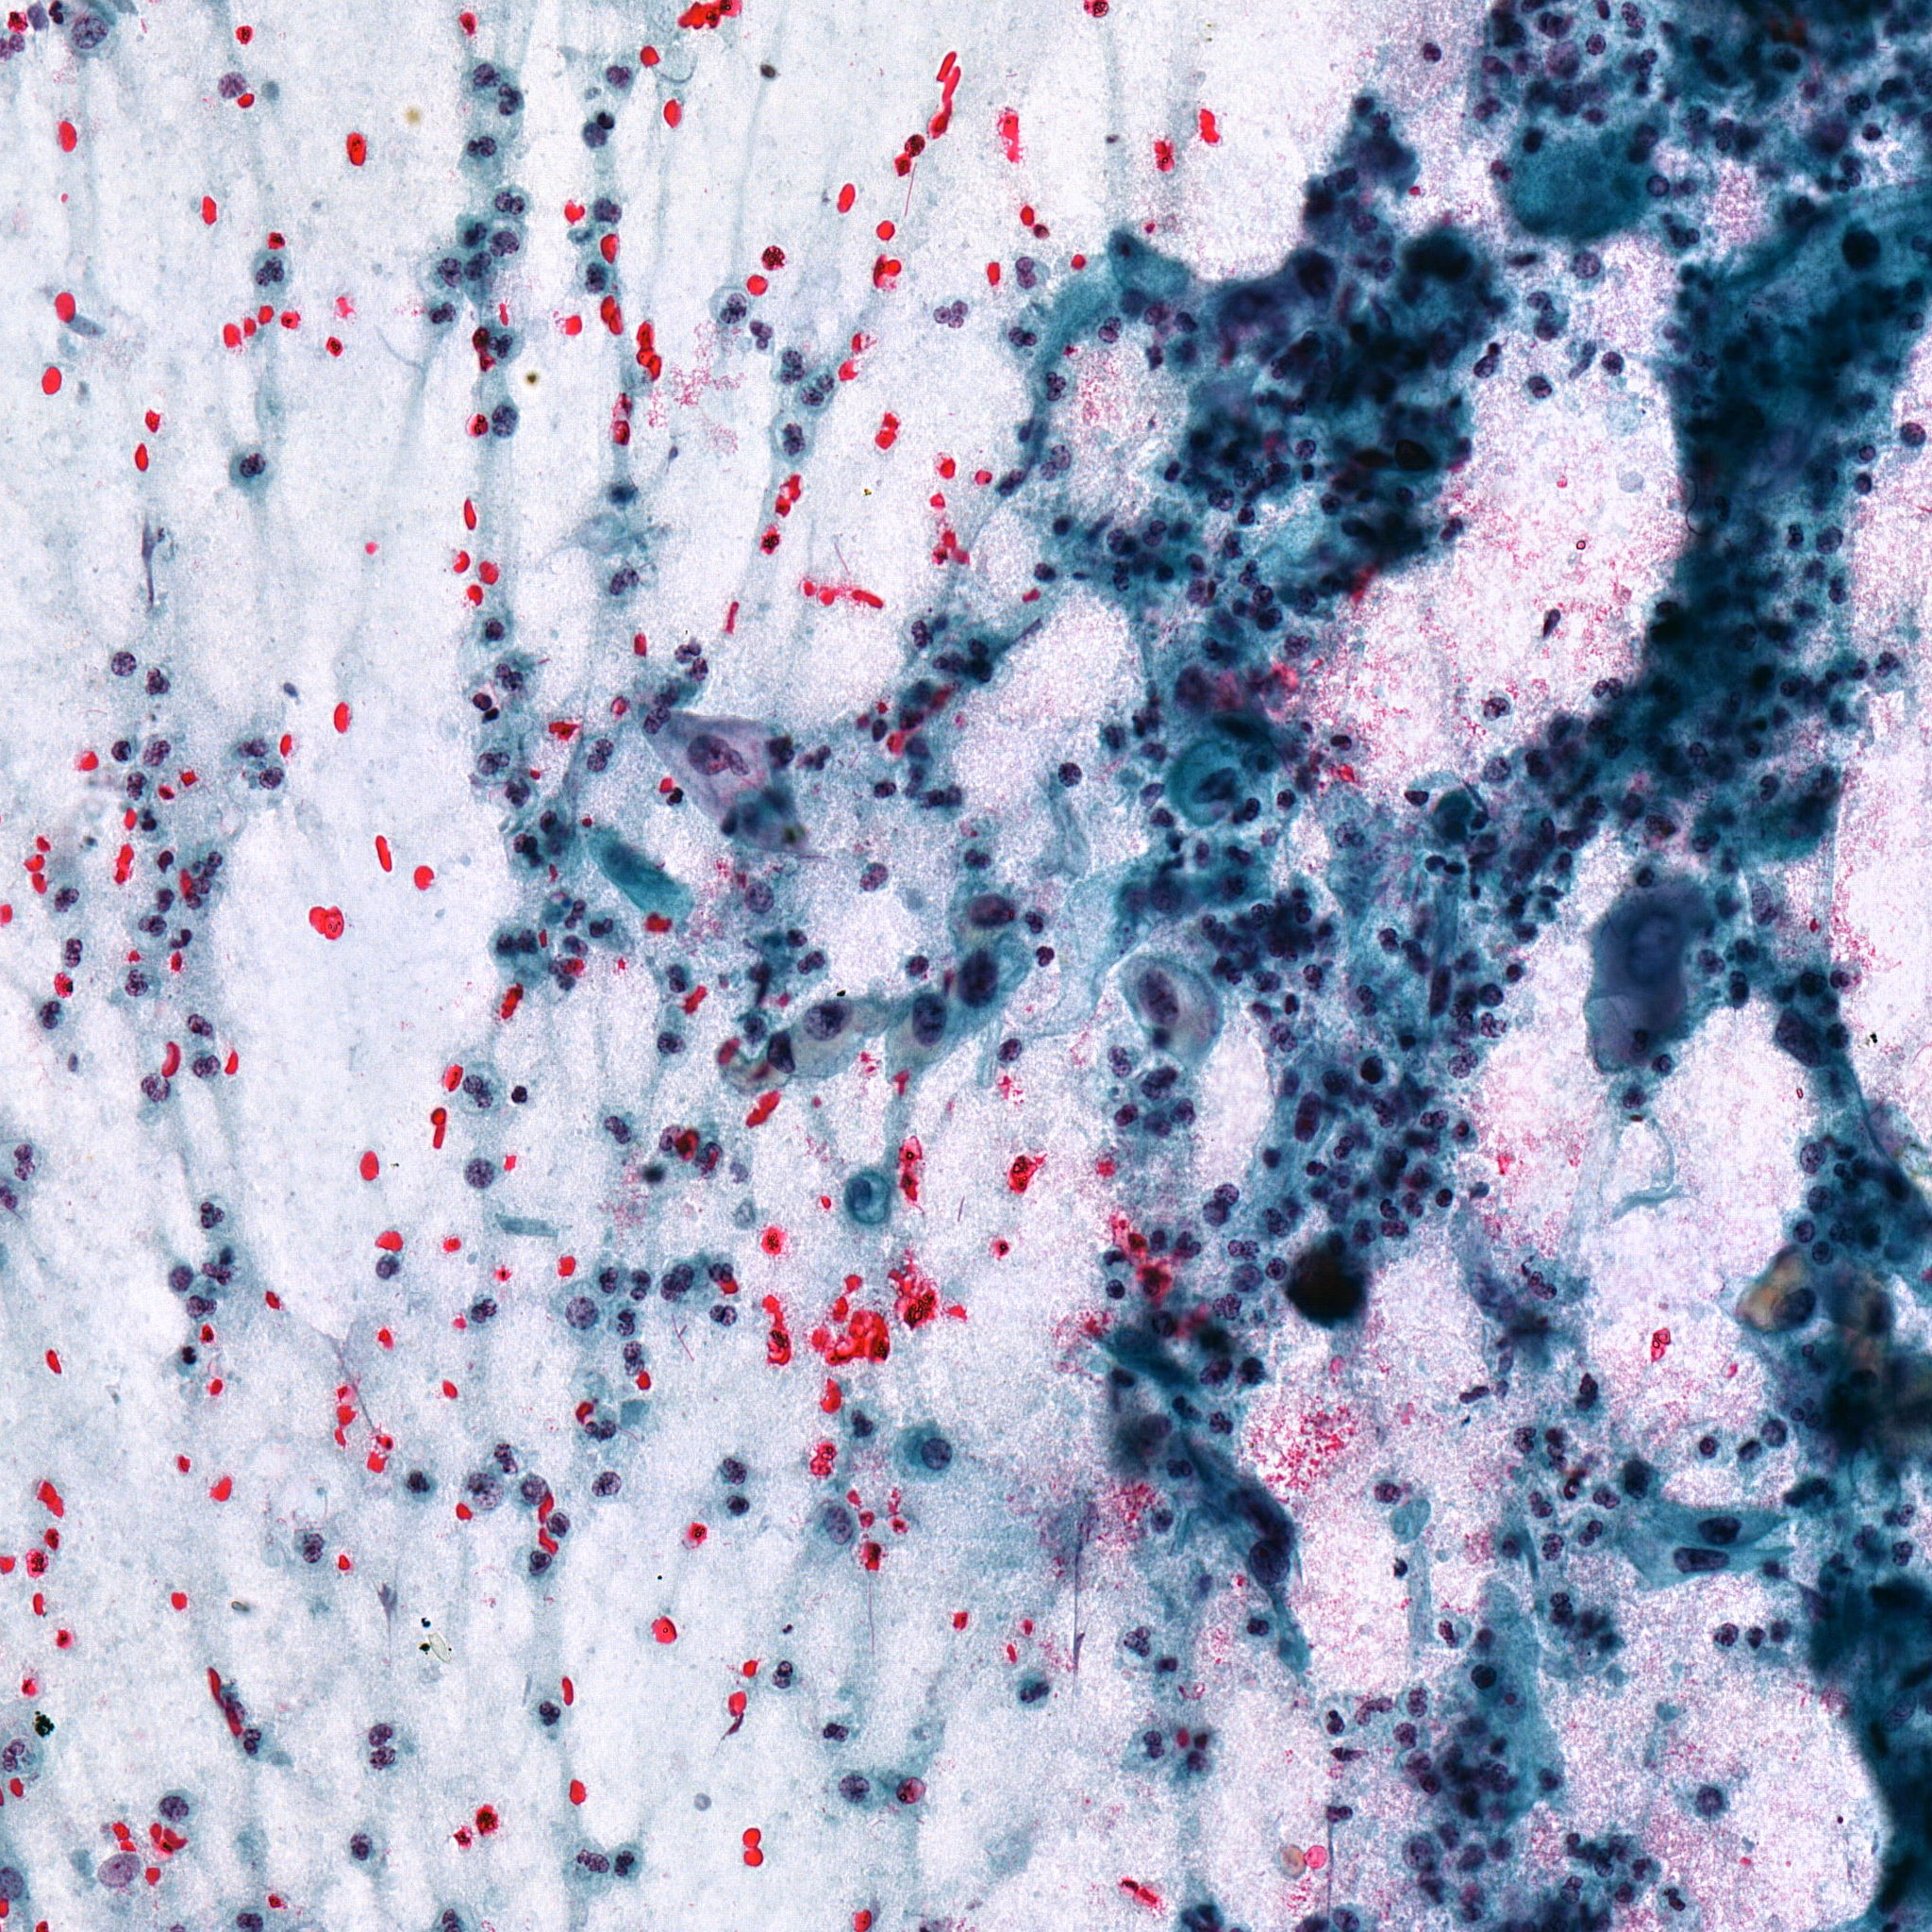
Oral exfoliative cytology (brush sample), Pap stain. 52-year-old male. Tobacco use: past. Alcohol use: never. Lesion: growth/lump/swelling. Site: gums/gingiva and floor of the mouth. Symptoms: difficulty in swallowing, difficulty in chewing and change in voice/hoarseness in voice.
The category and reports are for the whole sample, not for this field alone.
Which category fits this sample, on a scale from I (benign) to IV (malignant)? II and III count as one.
Category IV: malignant cells.
First report, for the patient: Squamous cell carcinoma.
Second report, for this slide: Bizarre cells, multinucleation, notched nucleus, eosinophilic prominent nucleoli, tadpole cells are present; SCC.
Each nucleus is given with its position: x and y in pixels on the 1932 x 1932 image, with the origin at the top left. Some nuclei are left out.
Nuclei: x=709, y=756; x=1213, y=786; x=1157, y=997; x=827, y=1020; x=929, y=1021; x=782, y=1053; x=1270, y=1563